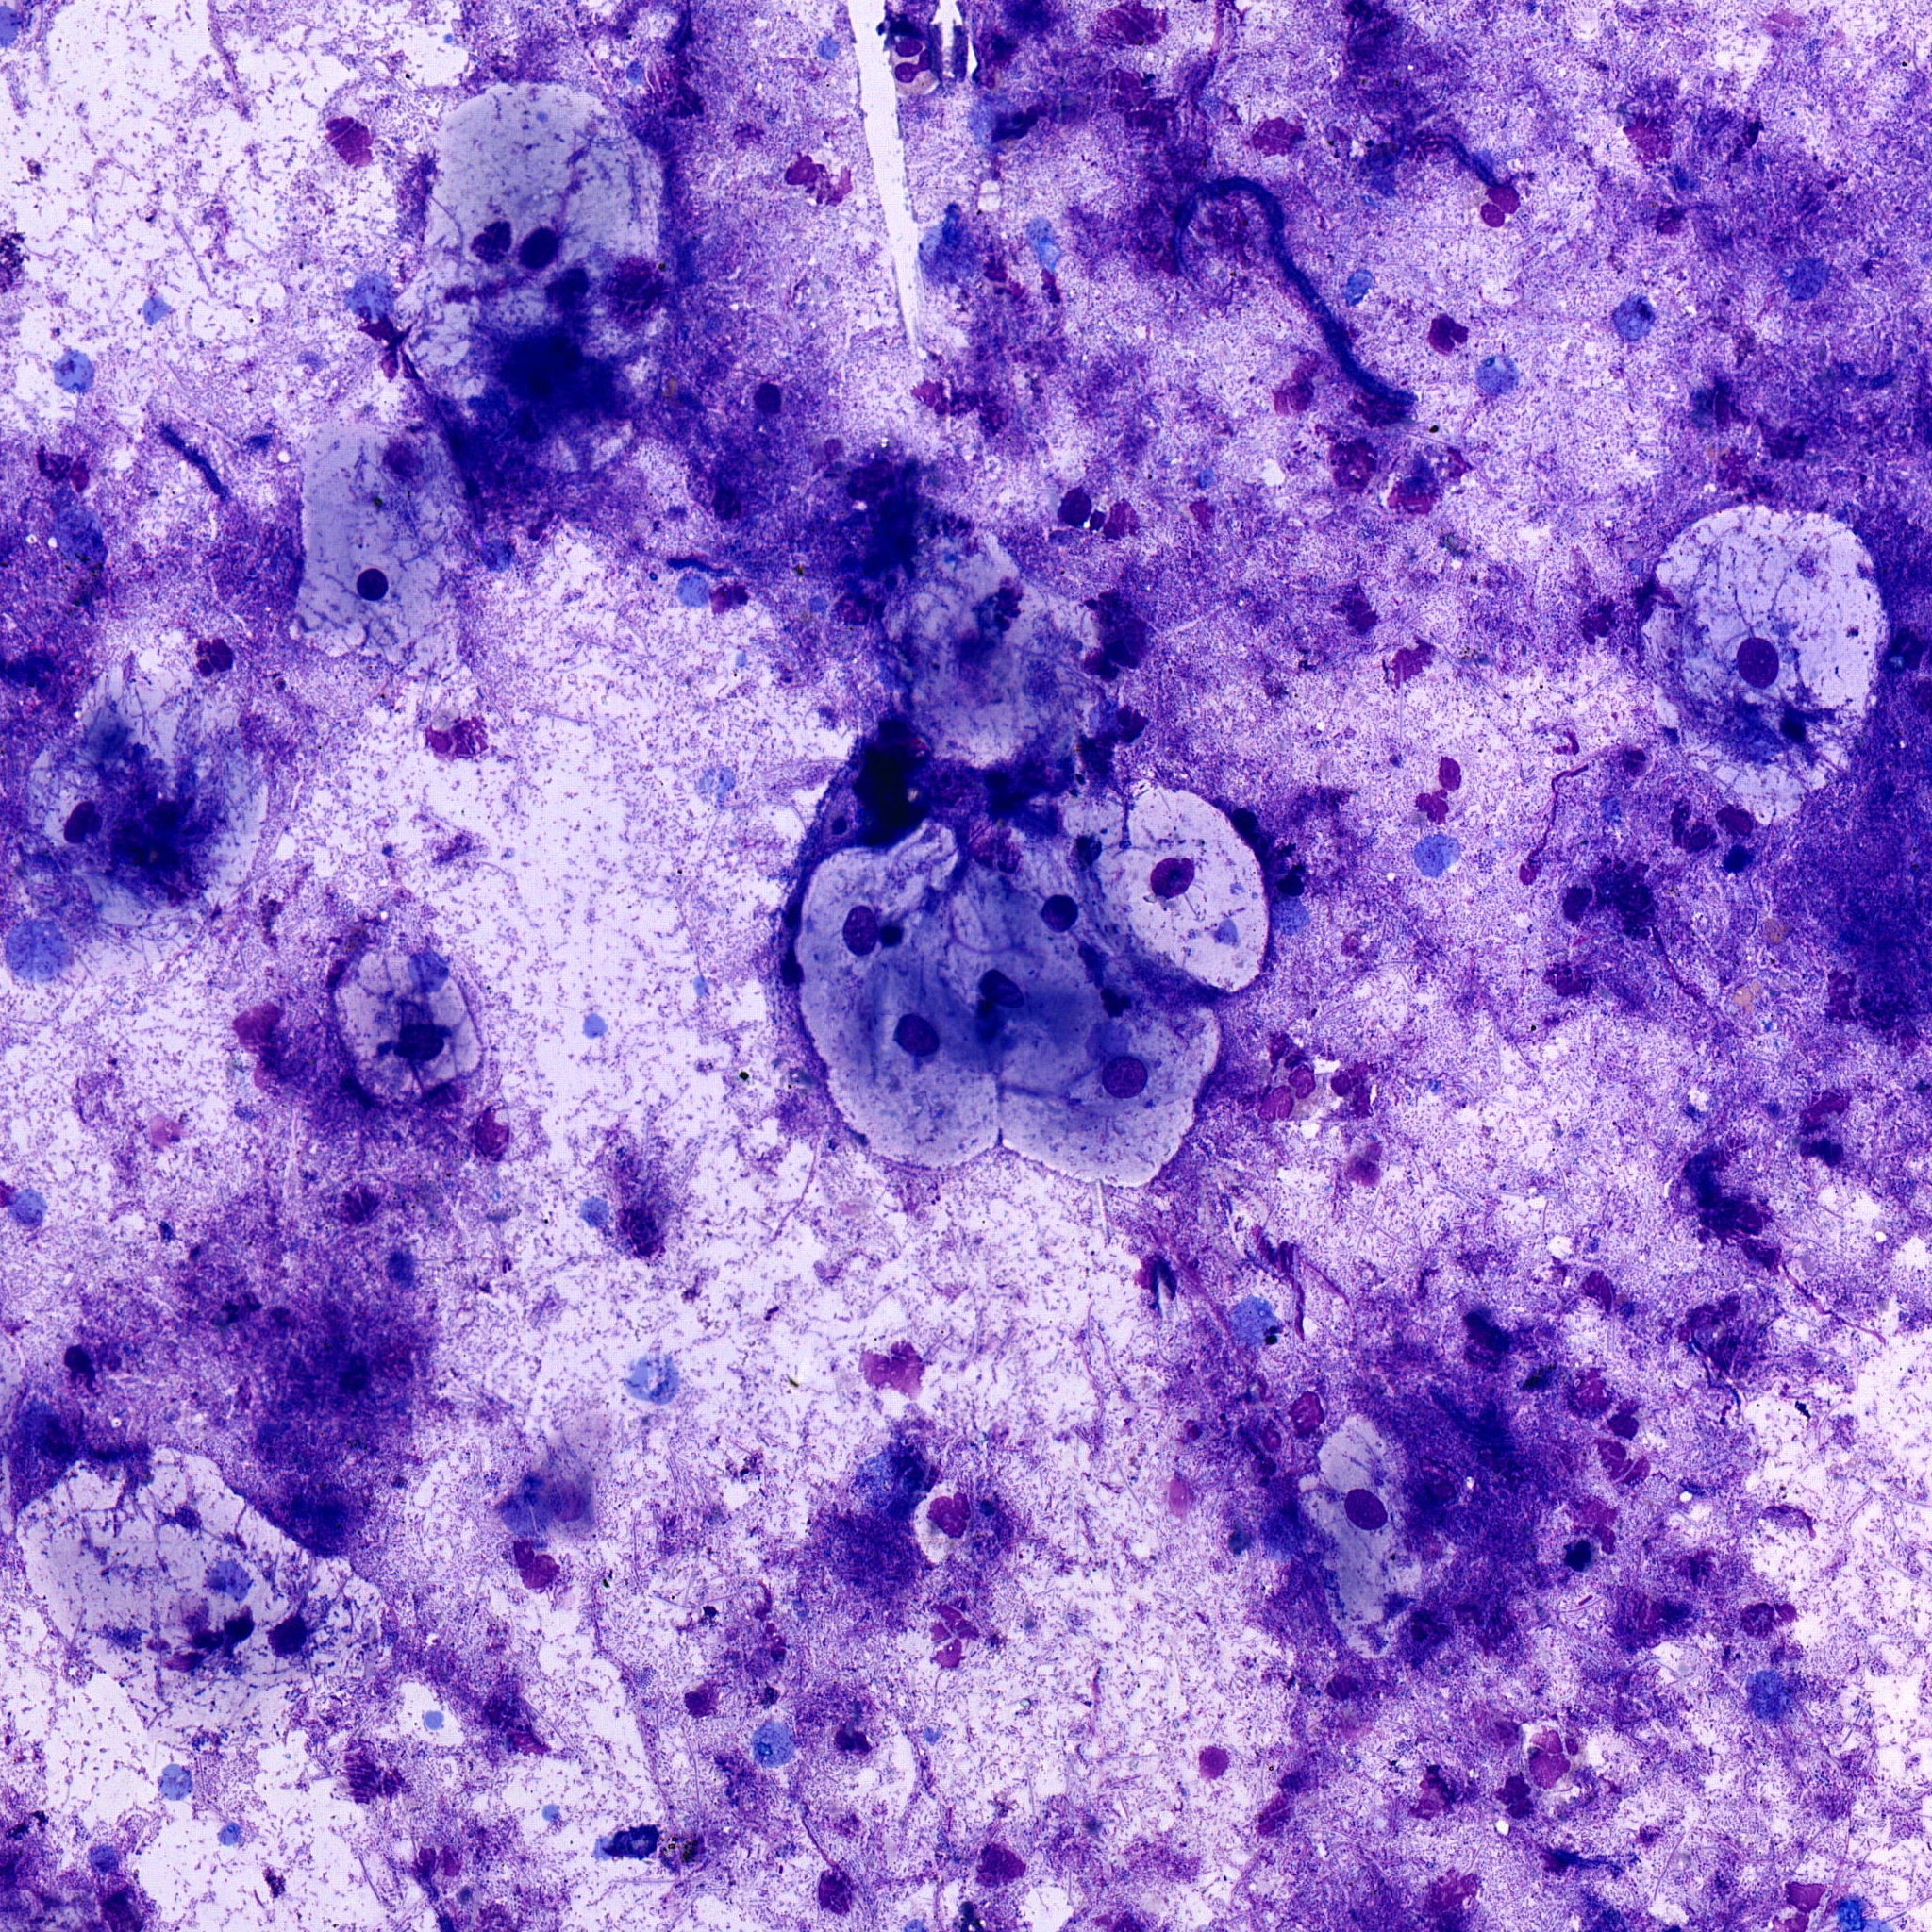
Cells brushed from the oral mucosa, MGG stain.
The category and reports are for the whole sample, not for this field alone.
Sample category I (scale I to IV): benign squamous cells without atypia.
First report, for the patient: Normal.
Second report, for this slide: Normal.
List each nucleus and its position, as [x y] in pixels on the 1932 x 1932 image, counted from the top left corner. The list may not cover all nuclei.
Nuclei: [539 248]; [767 397]; [1076 507]; [372 584]; [1756 662]; [83 822]; [1172 877]; [1060 914]; [861 930]; [1001 989]; [916 1034]; [420 1043]; [1124 1077]; [402 1271]; [1366 1509]; [238 1627]; [838 1894]